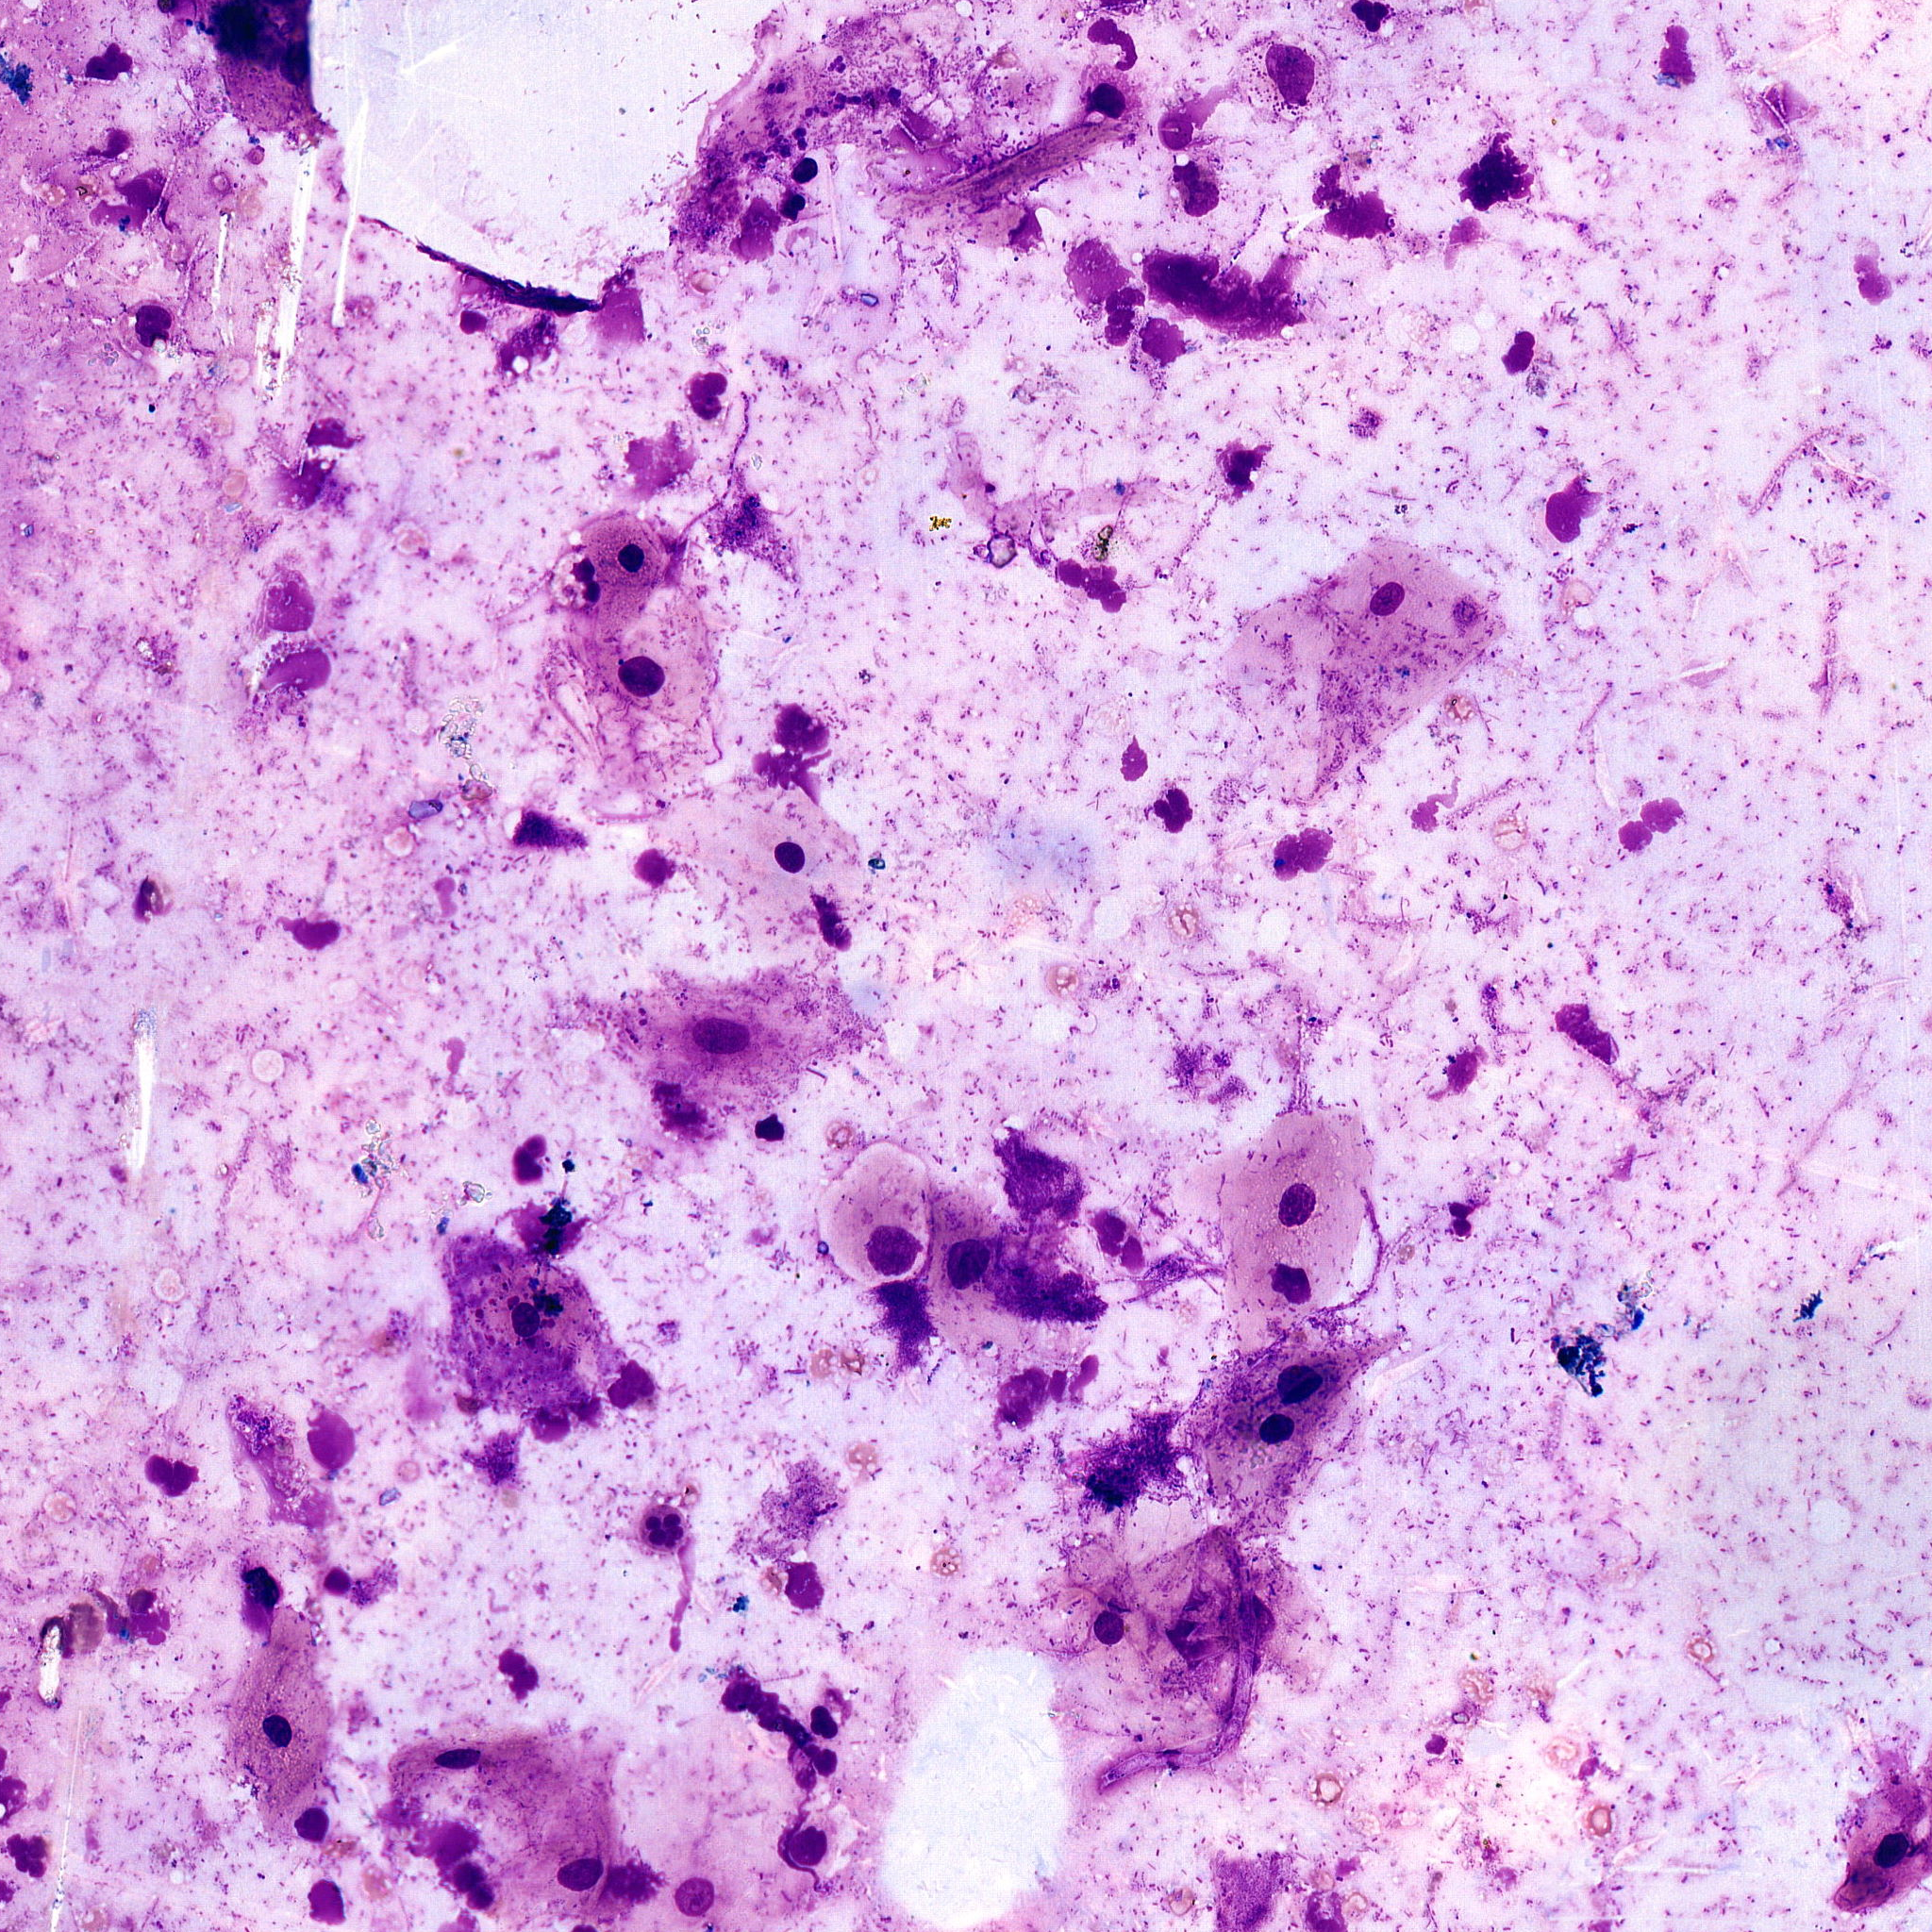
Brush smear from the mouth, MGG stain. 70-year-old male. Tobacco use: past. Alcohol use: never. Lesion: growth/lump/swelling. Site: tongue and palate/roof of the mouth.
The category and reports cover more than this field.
Sample category IV (scale I to IV): malignant cells with marked atypia.
Original report on the patient: Squamous cell carcinoma.
Later read of this slide: Enlarged nucleus, nuclear pleomorphism, N/C ratio, crumpled chromatin; SCC.
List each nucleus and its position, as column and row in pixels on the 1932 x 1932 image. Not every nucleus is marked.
Nuclei: column 631, row 558; column 1387, row 598; column 641, row 676; column 790, row 858; column 721, row 1035; column 1296, row 1204; column 893, row 1250; column 968, row 1264; column 1289, row 1283; column 527, row 1320; column 1301, row 1385; column 1277, row 1428; column 1108, row 1628; column 277, row 1731; column 808, row 1847; column 1890, row 1850; column 580, row 1874; column 694, row 1899